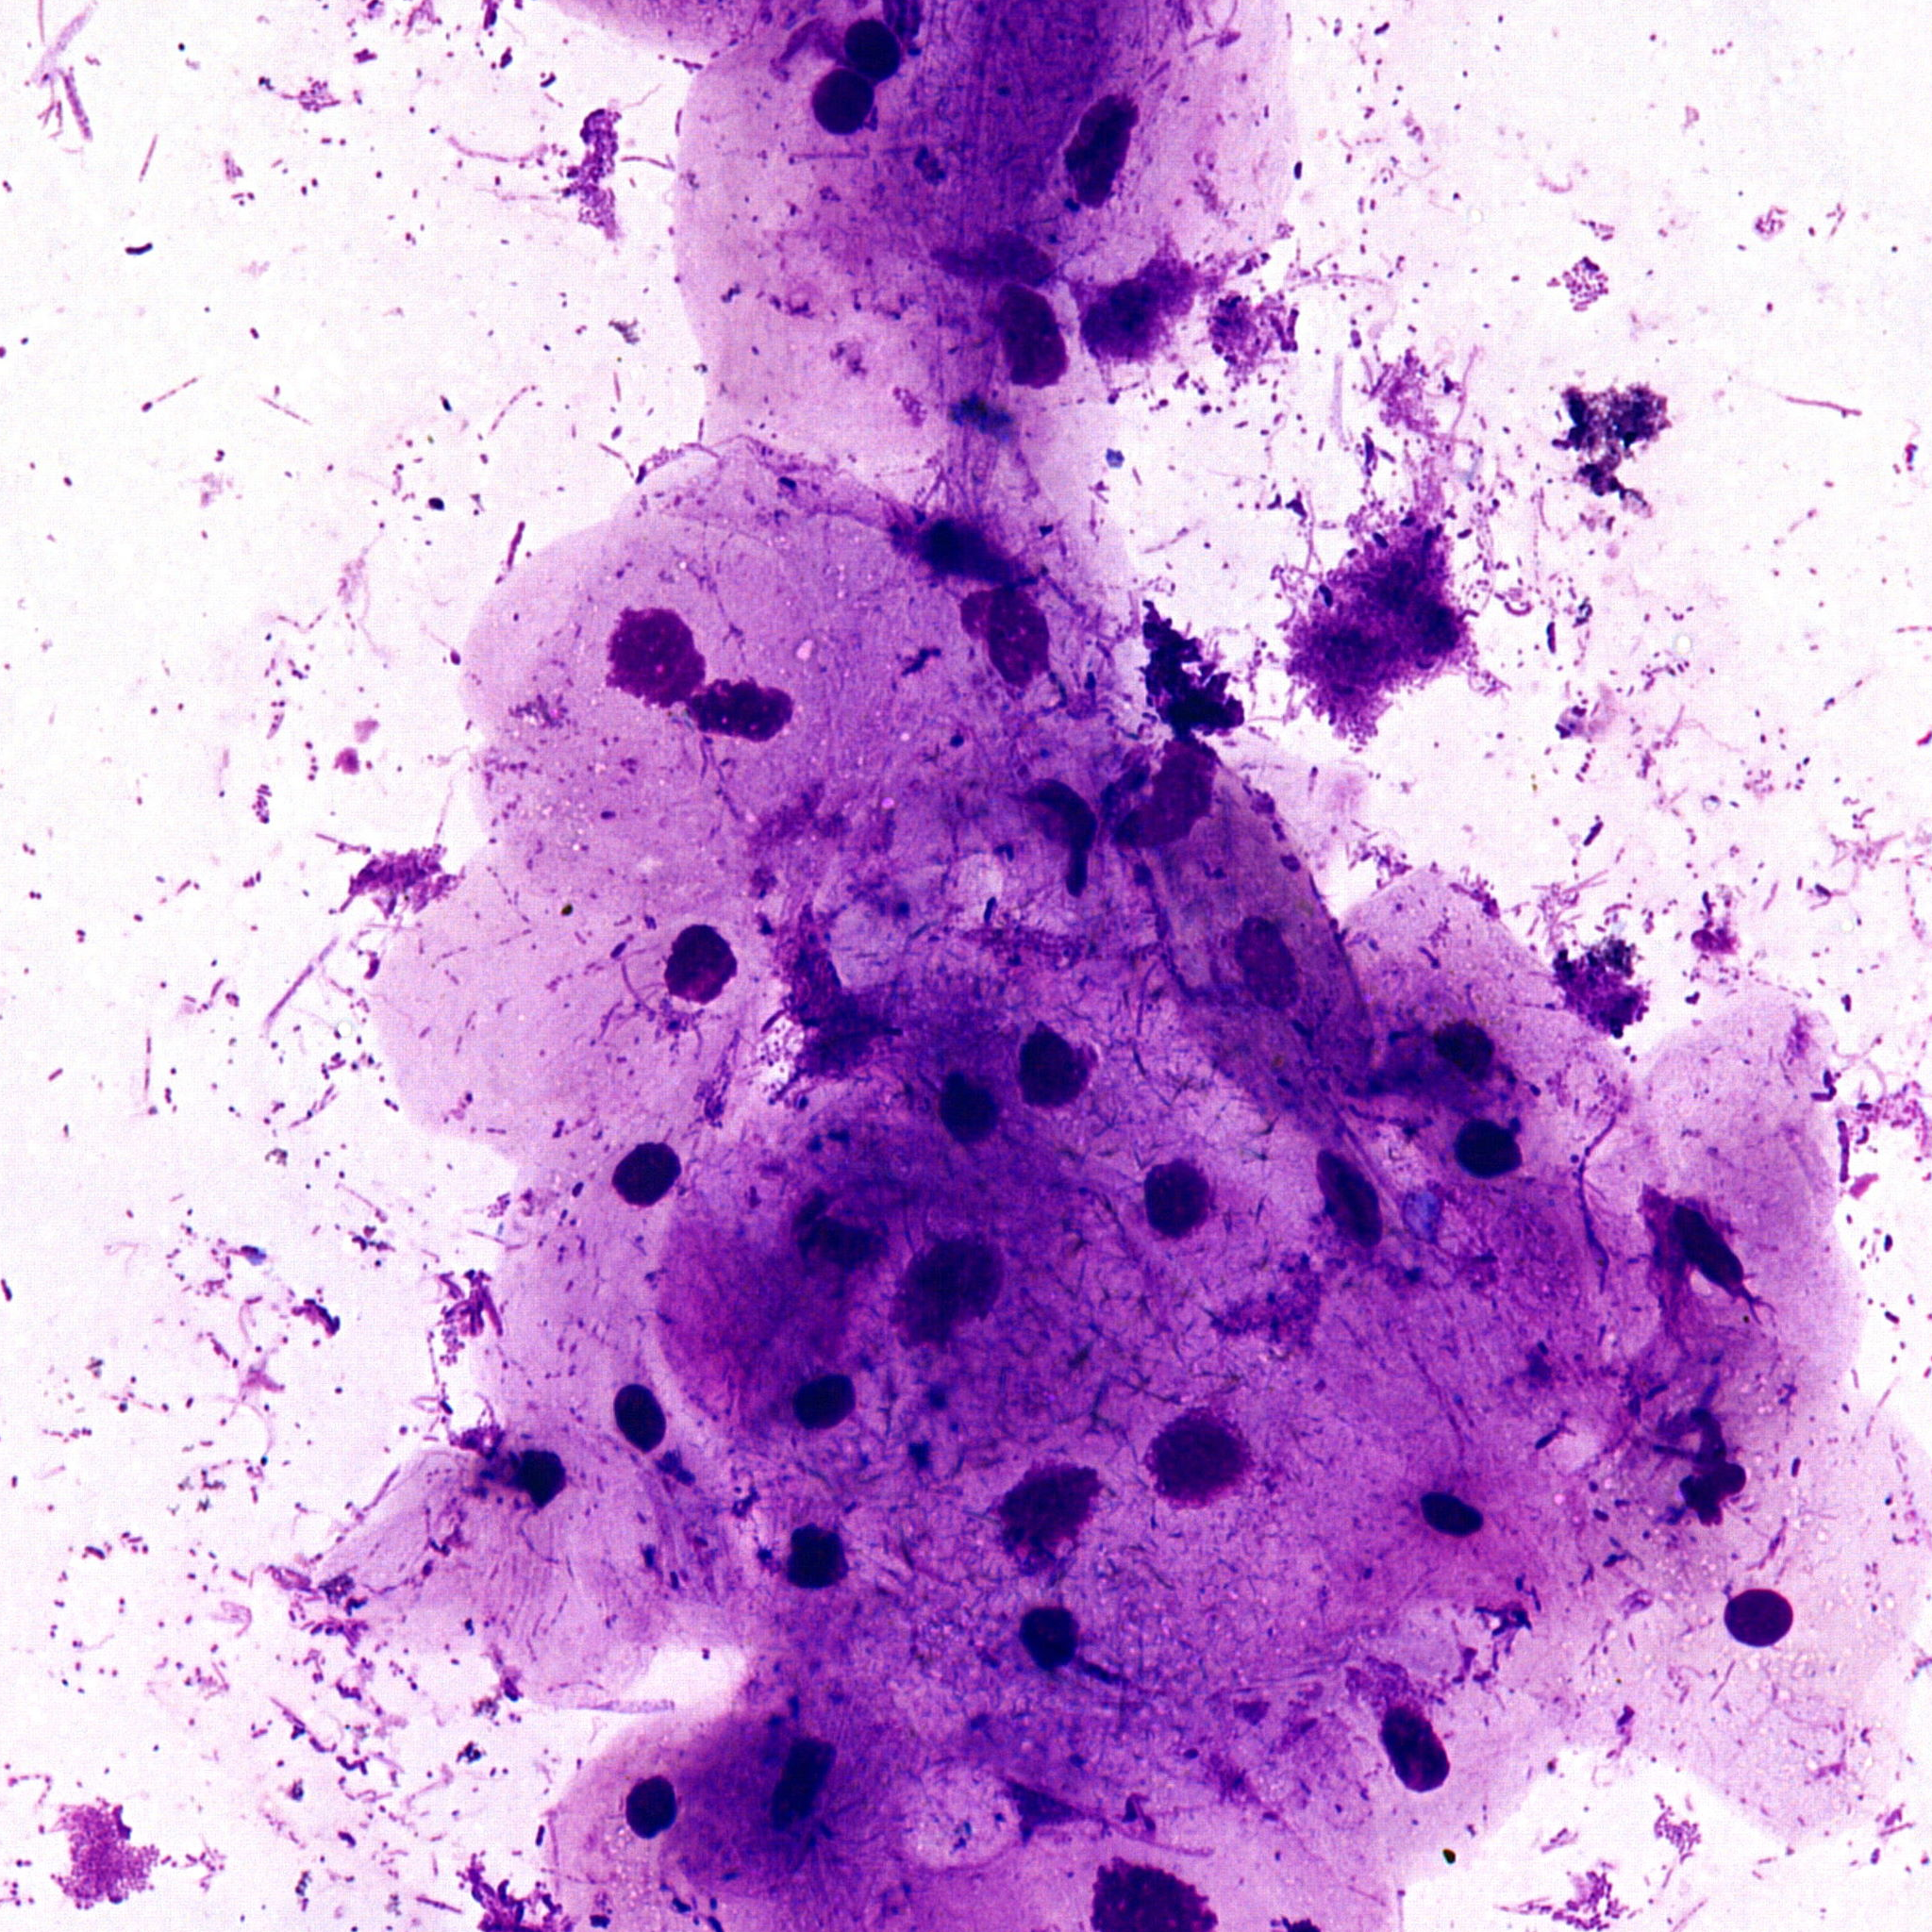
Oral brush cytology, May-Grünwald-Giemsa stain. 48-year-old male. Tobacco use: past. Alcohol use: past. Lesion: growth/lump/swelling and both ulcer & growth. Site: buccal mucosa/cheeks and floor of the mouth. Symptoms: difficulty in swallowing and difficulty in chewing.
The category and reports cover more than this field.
Sample category I (scale I to IV): benign squamous cells without atypia.
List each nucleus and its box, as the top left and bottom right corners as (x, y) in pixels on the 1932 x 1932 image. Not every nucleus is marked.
Nuclei: (843, 19), (901, 81); (810, 68), (874, 134); (1067, 97), (1134, 206); (999, 286), (1067, 385); (984, 586), (1049, 688); (611, 610), (700, 704); (1239, 921), (1295, 1005); (664, 924), (736, 1004); (1436, 1021), (1492, 1076); (1021, 1028), (1089, 1107); (943, 1074), (997, 1141); (1458, 1123), (1522, 1175); (611, 1142), (681, 1206); (1316, 1149), (1382, 1246); (1145, 1163), (1205, 1233); (897, 1235), (1002, 1334); (794, 1374), (855, 1428); (613, 1384), (665, 1452); (1143, 1408), (1251, 1506); (1421, 1493), (1482, 1535); (789, 1526), (845, 1588); (1725, 1591), (1792, 1646); (1021, 1607), (1079, 1668); (1380, 1706), (1449, 1791); (625, 1776), (677, 1838)
Patient's initial cytology report: Normal.
Review of this slide: Normal.